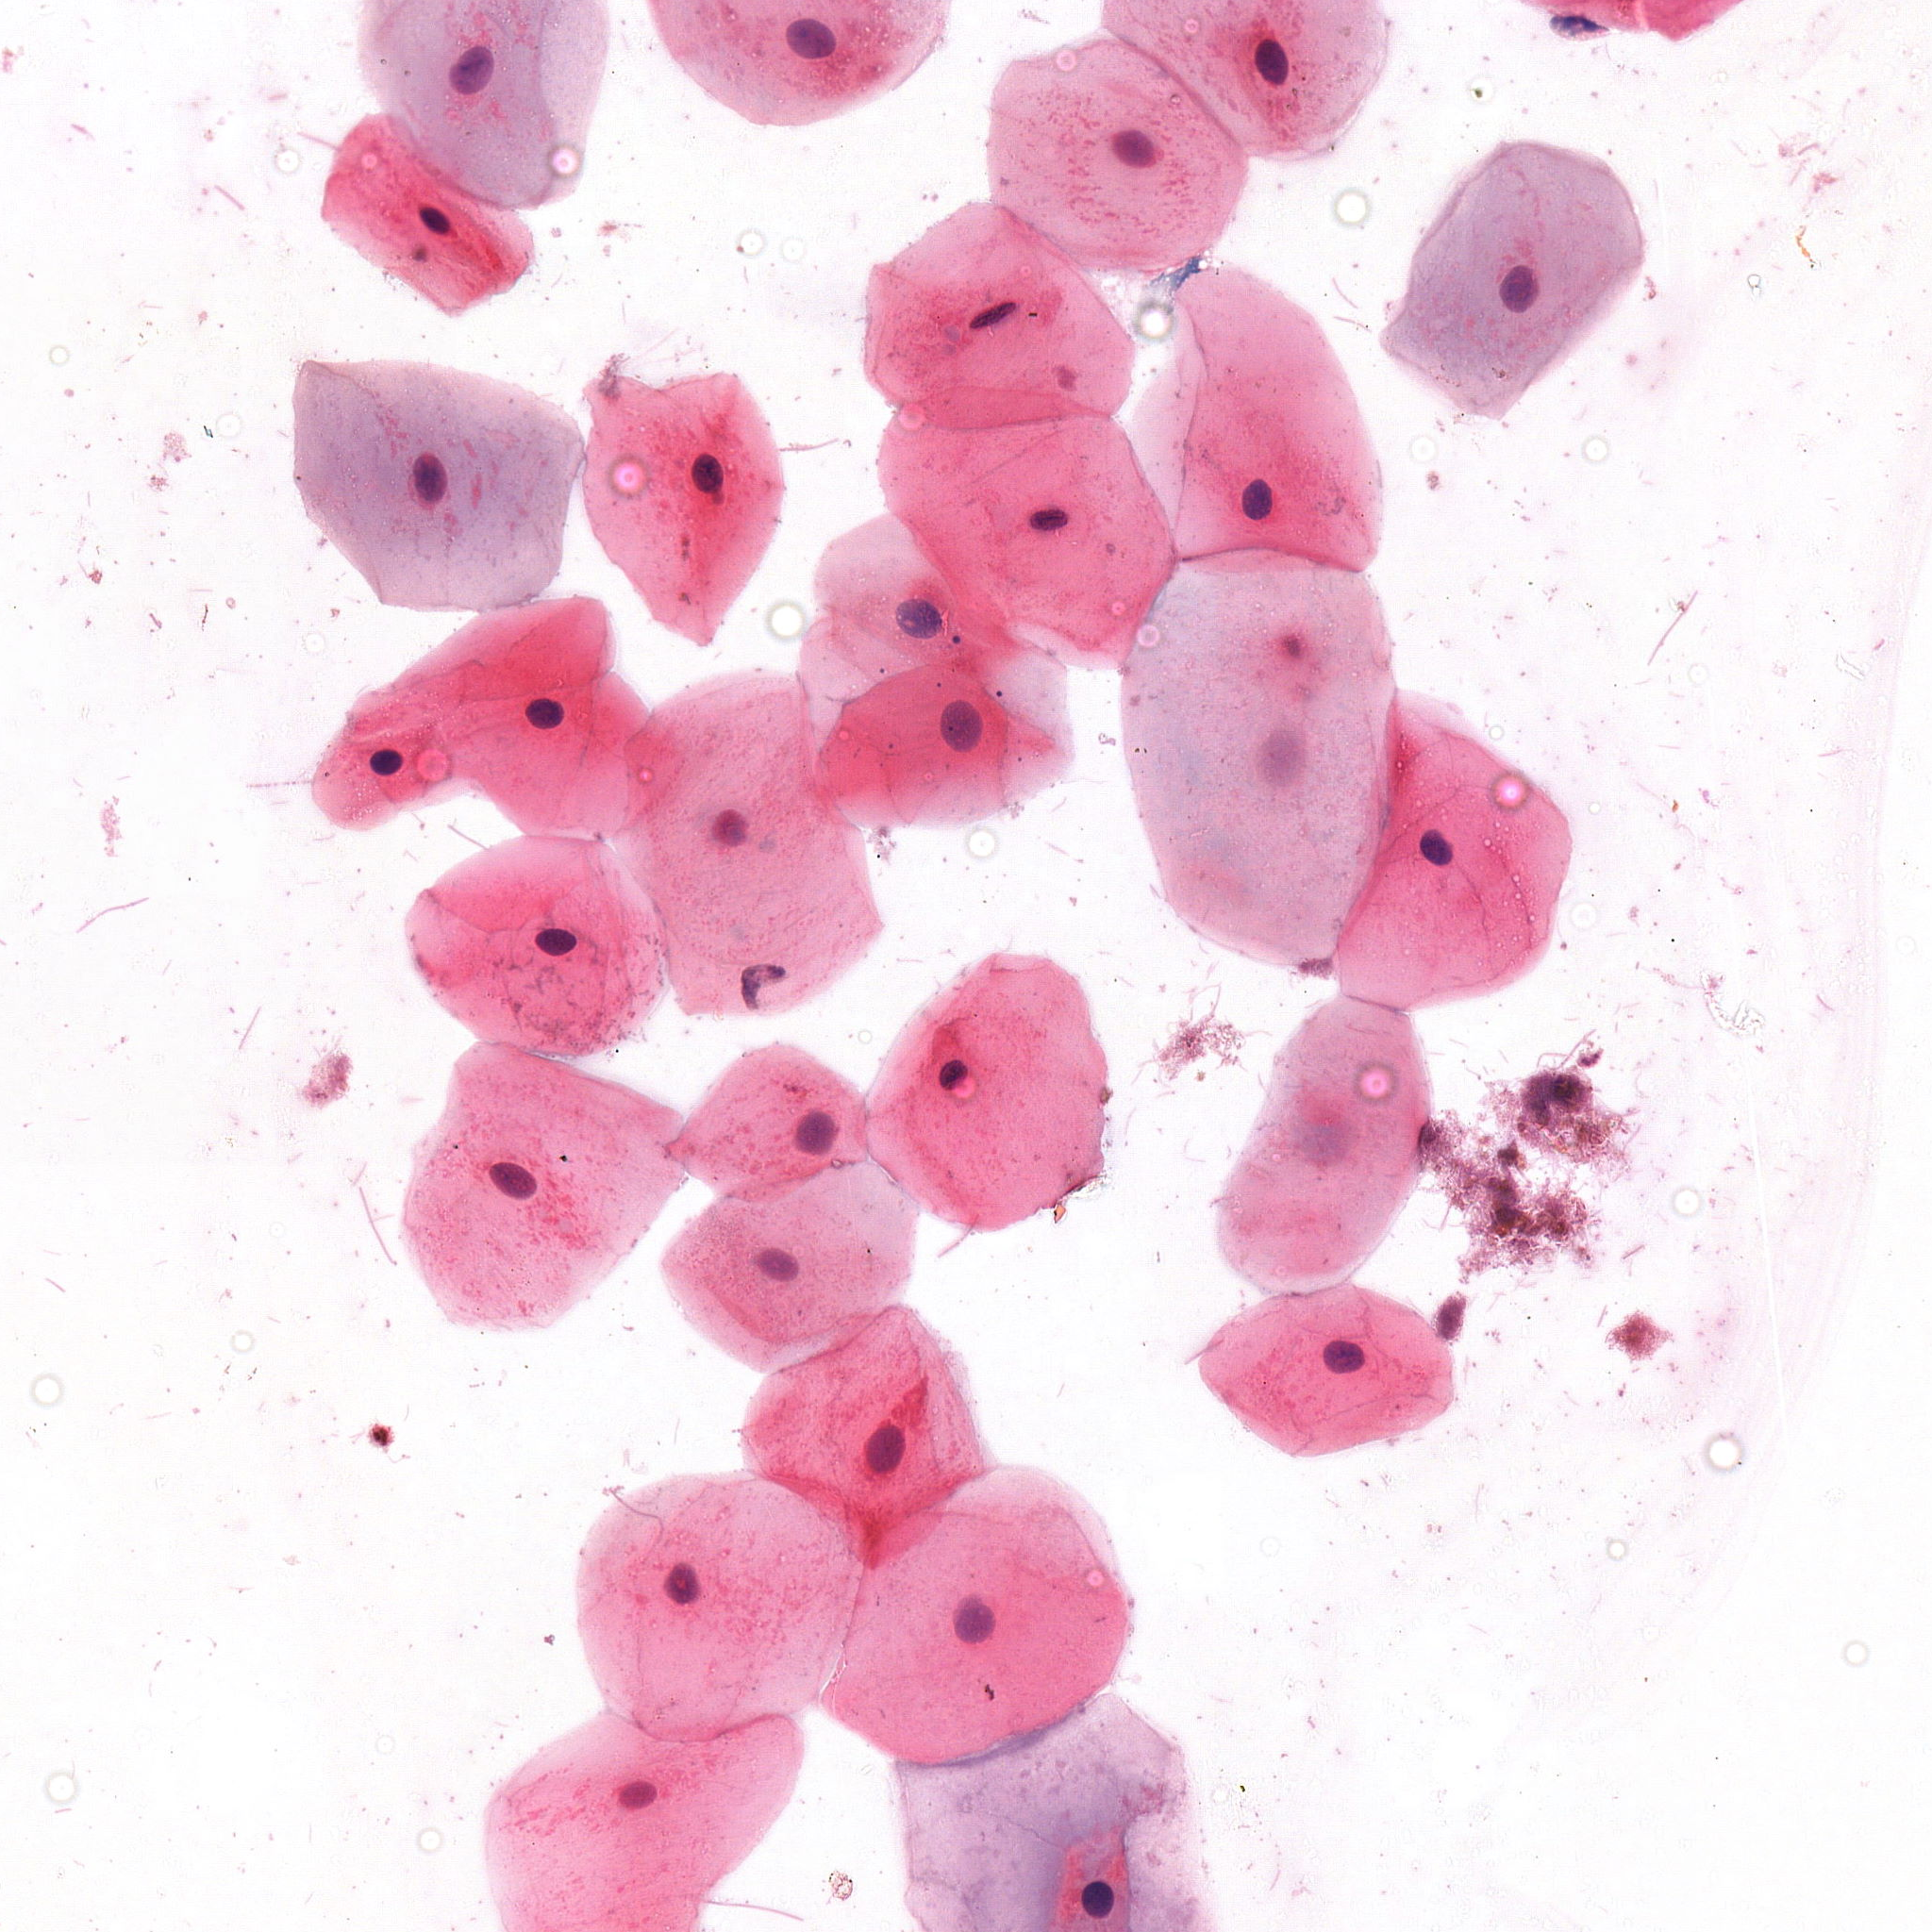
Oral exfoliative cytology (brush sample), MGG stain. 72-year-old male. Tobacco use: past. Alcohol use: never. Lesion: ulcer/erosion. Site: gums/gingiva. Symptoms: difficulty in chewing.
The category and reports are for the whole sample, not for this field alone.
Sample category I (scale I to IV): normal or benign squamous epithelial cells, no cytological atypia.
Patient's initial cytology report: Normal.
Review of this slide: NILM.
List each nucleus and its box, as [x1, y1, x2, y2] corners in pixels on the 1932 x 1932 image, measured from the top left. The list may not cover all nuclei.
Nuclei: [784, 18, 837, 58]; [1254, 39, 1289, 86]; [449, 44, 495, 98]; [1109, 130, 1161, 169]; [419, 208, 449, 235]; [1500, 264, 1538, 314]; [971, 301, 1016, 329]; [690, 452, 724, 492]; [412, 452, 447, 502]; [1241, 478, 1272, 520]; [1030, 508, 1068, 529]; [895, 597, 941, 639]; [525, 697, 564, 729]; [941, 699, 983, 753]; [1255, 723, 1307, 793]; [370, 749, 403, 775]; [711, 808, 747, 846]; [1419, 829, 1453, 866]; [534, 928, 578, 958]; [937, 1058, 969, 1092]; [793, 1110, 837, 1158]; [1303, 1124, 1347, 1164]; [489, 1163, 536, 1201]; [758, 1247, 799, 1282]; [1324, 1340, 1365, 1374]; [864, 1424, 906, 1474]; [666, 1564, 701, 1605]; [953, 1599, 995, 1643]; [619, 1781, 658, 1809]; [1083, 1882, 1115, 1919]